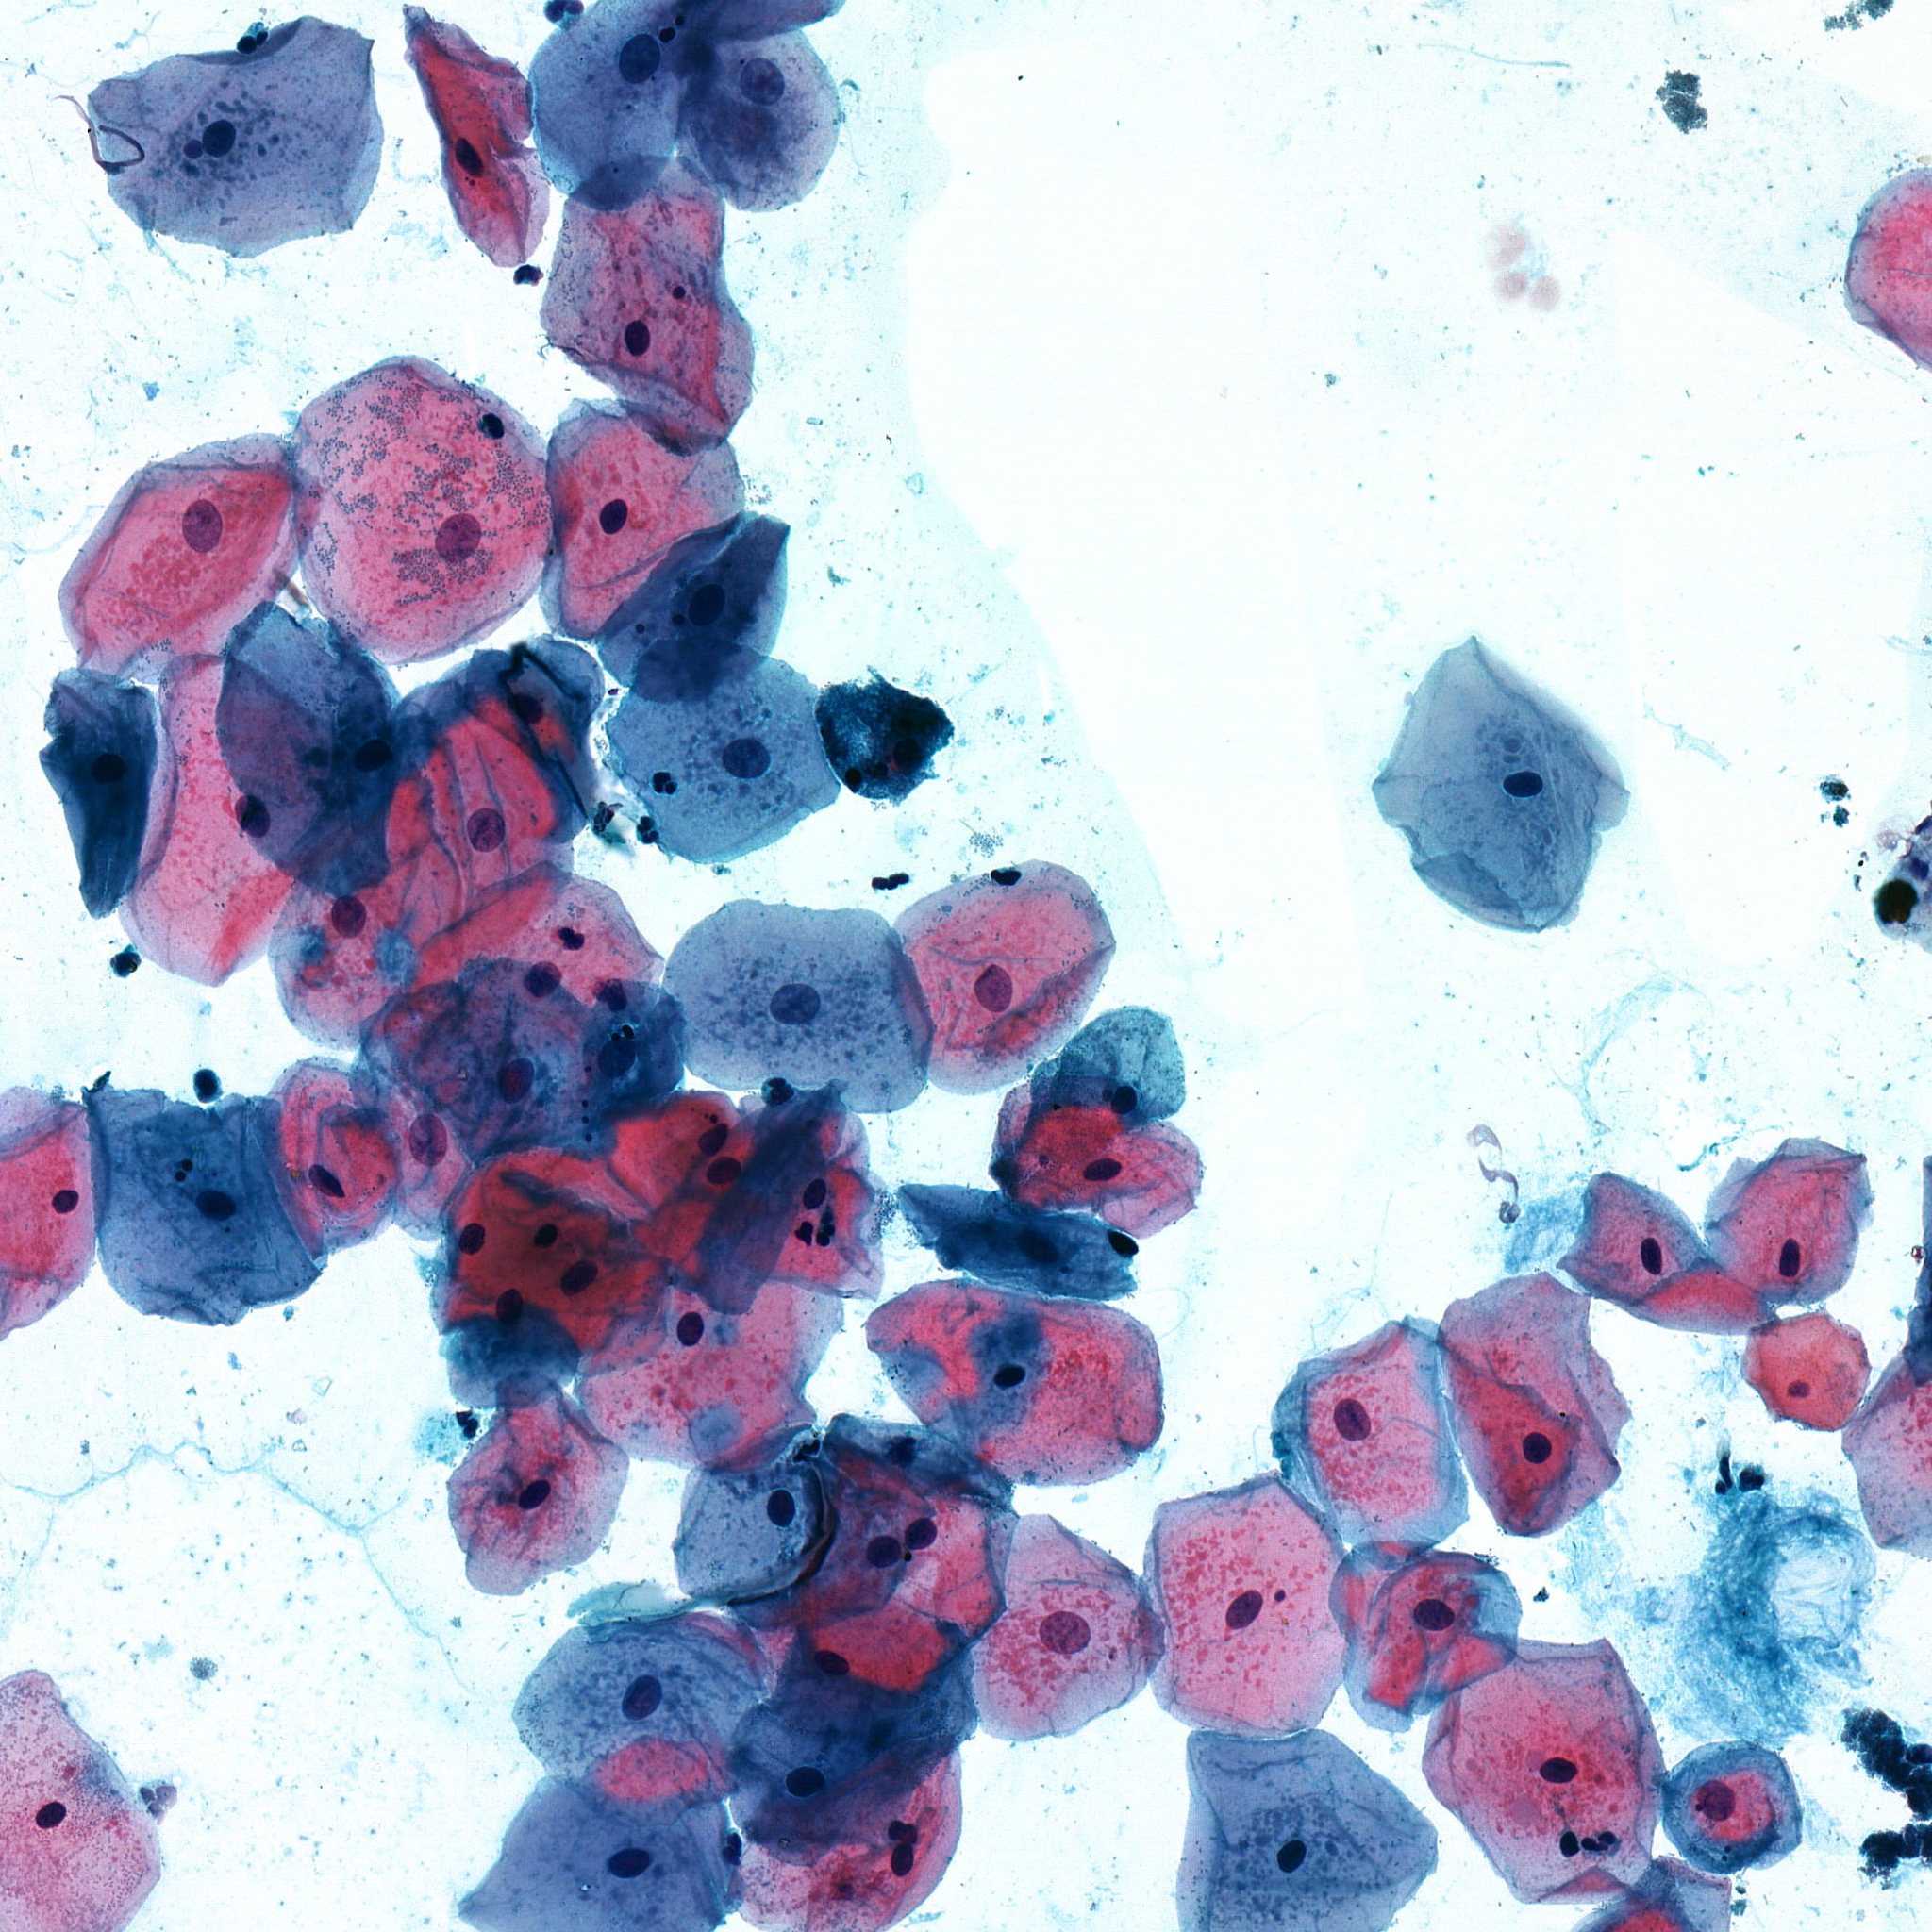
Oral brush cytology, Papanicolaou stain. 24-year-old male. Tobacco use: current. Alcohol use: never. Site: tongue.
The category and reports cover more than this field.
The sample was graded category I on a scale from I to IV: normal or benign squamous epithelial cells, no cytological atypia.
Patient's initial cytology report: Normal.
Review of this slide: NILM.
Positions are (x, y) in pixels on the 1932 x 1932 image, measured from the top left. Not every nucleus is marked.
Nuclei: (639, 58); (761, 81); (218, 138); (469, 157); (637, 337); (614, 516); (202, 526); (458, 538); (706, 605); (373, 755); (745, 758); (108, 767); (1523, 784); (253, 816); (486, 829); (348, 916); (541, 980); (993, 988); (795, 1004); (616, 1056); (516, 1079); (1124, 1101); (427, 1140); (1102, 1169); (724, 1171); (326, 1181); (815, 1193); (65, 1201); (216, 1205); (546, 1236); (472, 1239); (1038, 1248); (1651, 1256); (1790, 1259); (579, 1278); (510, 1307); (690, 1329); (1010, 1377); (1798, 1389); (1352, 1419); (1537, 1447); (534, 1494); (781, 1508); (920, 1534); (884, 1551); (1244, 1609); (1434, 1614); (1064, 1632); (831, 1663); (642, 1697); (1558, 1770); (805, 1782); (1715, 1801); (51, 1815); (1291, 1855); (902, 1857); (629, 1863)